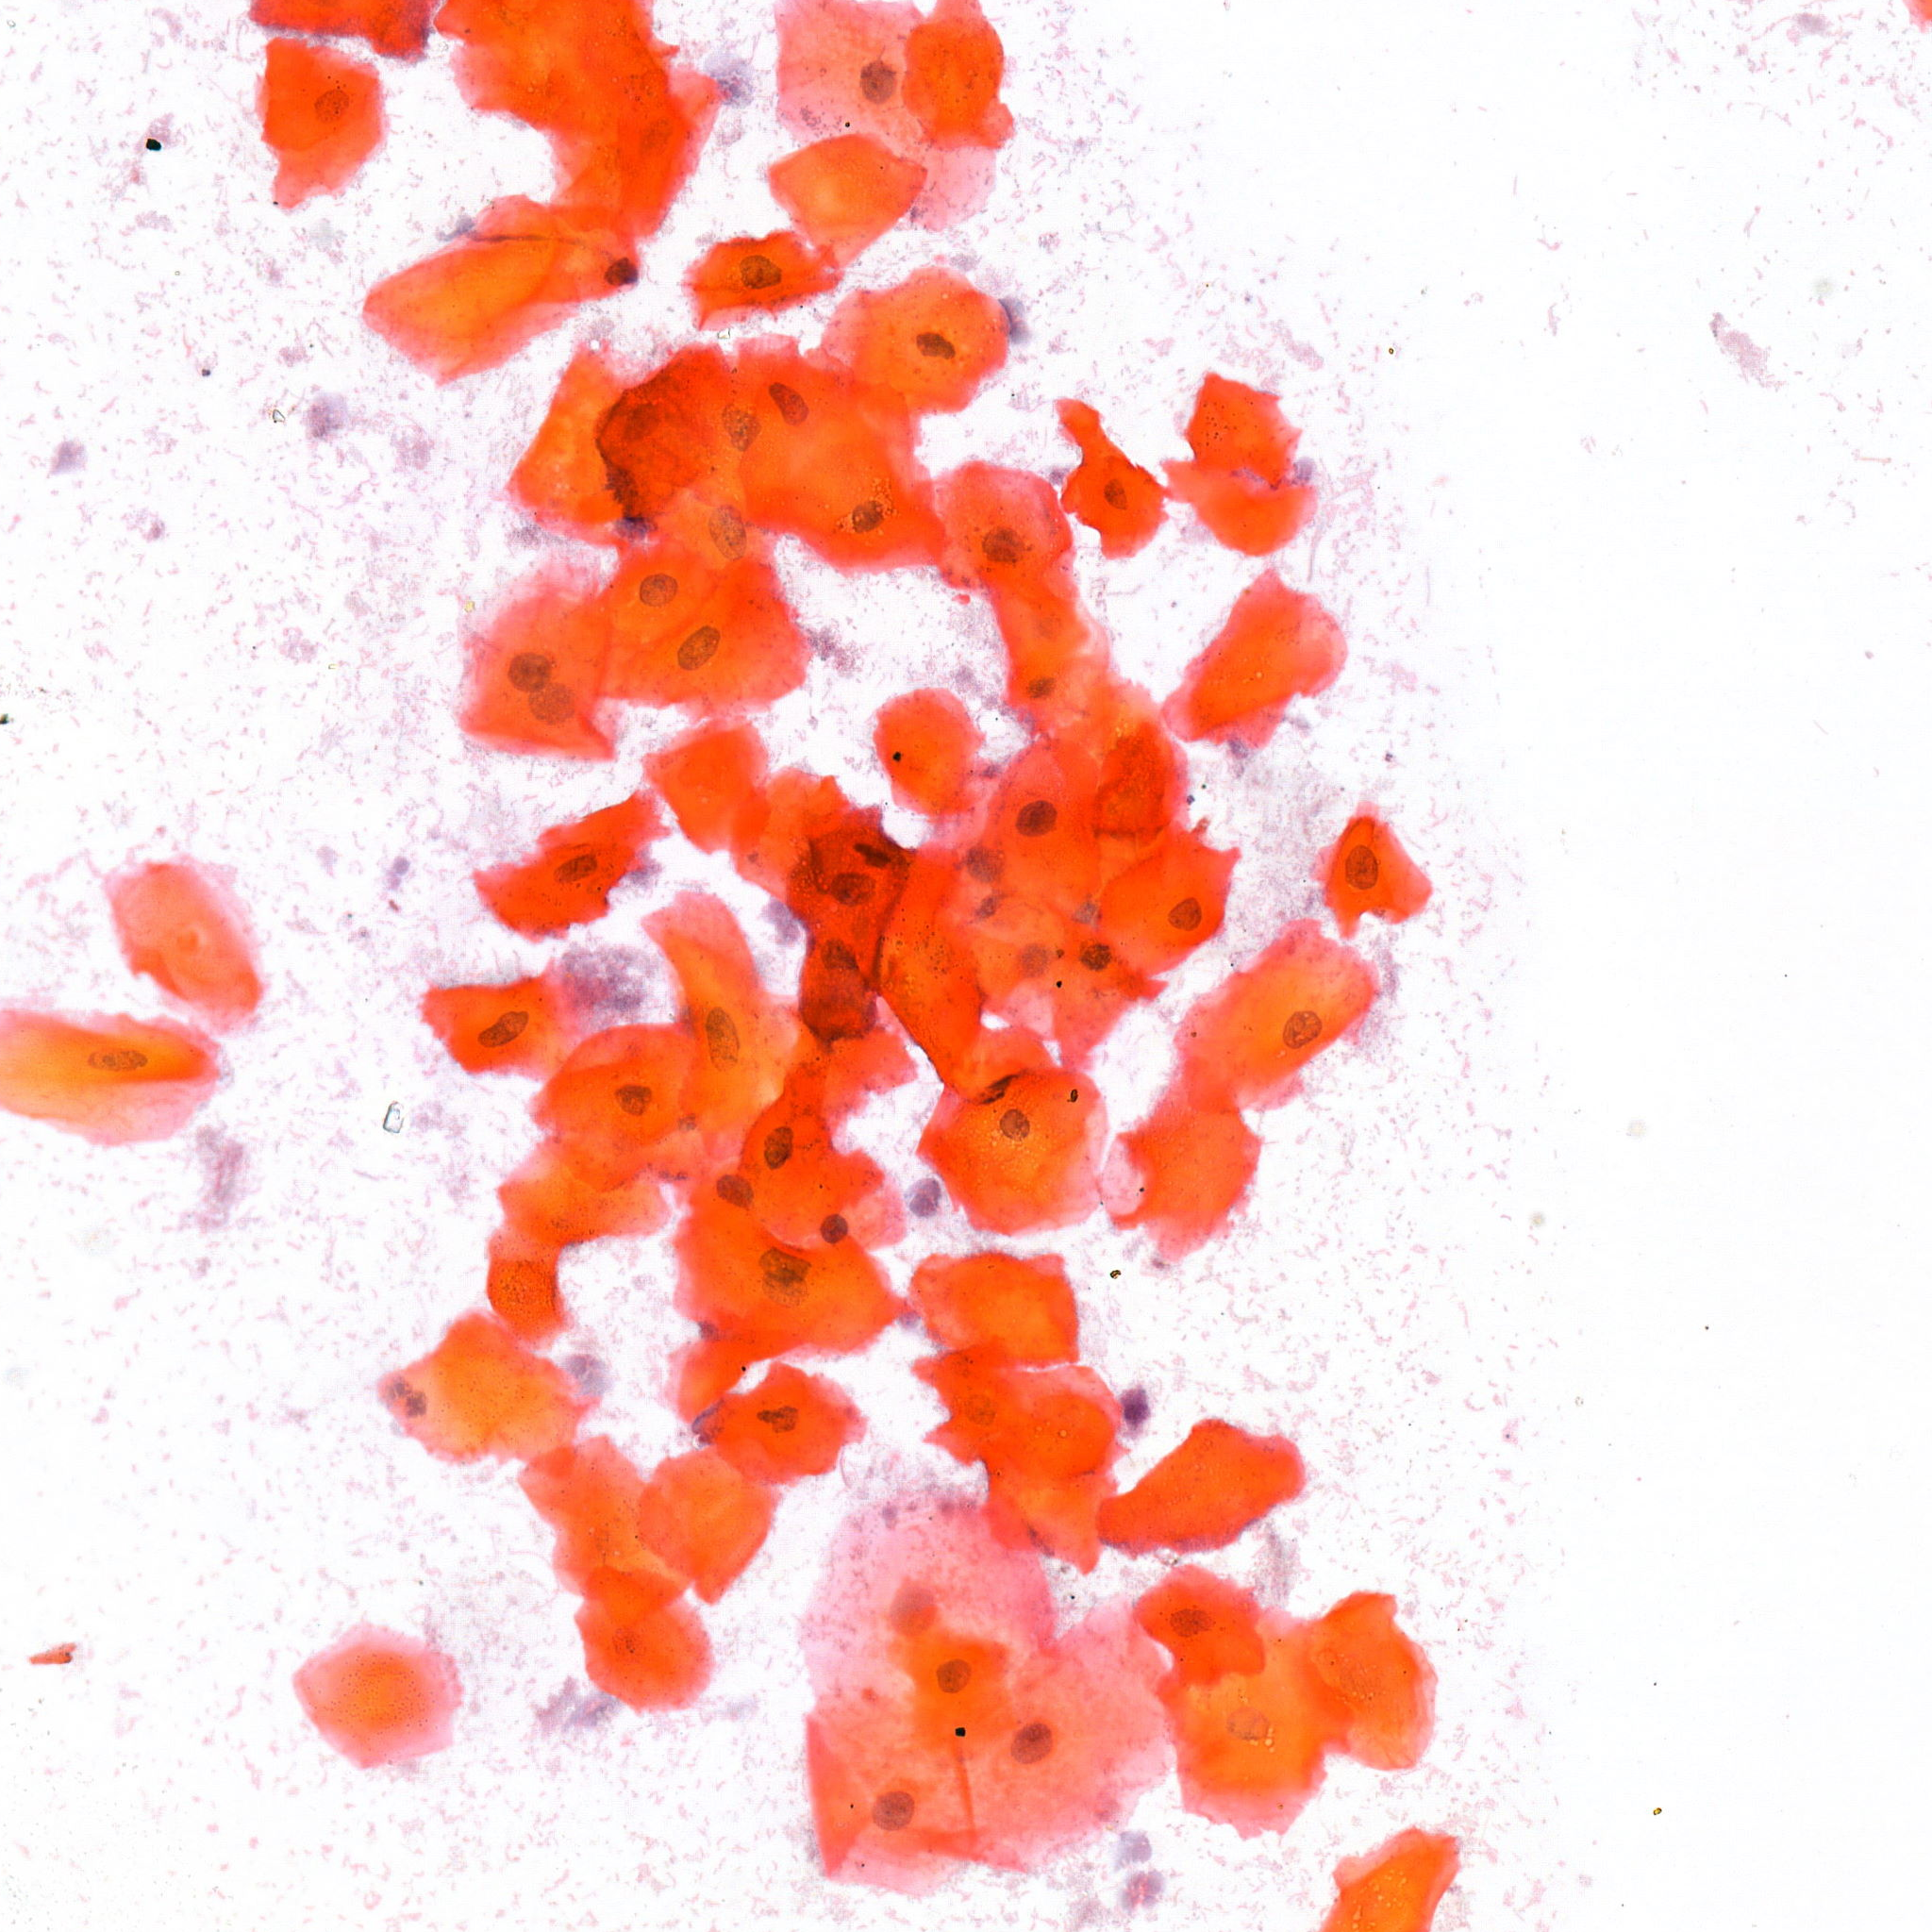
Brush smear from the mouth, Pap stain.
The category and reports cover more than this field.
The sample was graded category I on a scale from I to IV: benign squamous cells without atypia.
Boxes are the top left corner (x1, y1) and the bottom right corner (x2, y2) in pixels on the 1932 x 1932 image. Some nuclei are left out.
Nuclei: x1=861, y1=59, x2=897, y2=105; x1=316, y1=90, x2=347, y2=123; x1=740, y1=255, x2=782, y2=289; x1=608, y1=259, x2=637, y2=285; x1=914, y1=333, x2=955, y2=360; x1=769, y1=383, x2=808, y2=423; x1=724, y1=407, x2=760, y2=448; x1=1106, y1=479, x2=1127, y2=509; x1=852, y1=499, x2=884, y2=533; x1=709, y1=506, x2=745, y2=560; x1=985, y1=525, x2=1026, y2=564; x1=641, y1=575, x2=677, y2=607; x1=679, y1=626, x2=720, y2=673; x1=508, y1=653, x2=553, y2=692; x1=1028, y1=678, x2=1056, y2=698; x1=531, y1=683, x2=574, y2=723; x1=1016, y1=801, x2=1058, y2=837; x1=968, y1=848, x2=1007, y2=878; x1=1345, y1=844, x2=1378, y2=891; x1=550, y1=852, x2=598, y2=885; x1=830, y1=872, x2=876, y2=908; x1=1073, y1=904, x2=1103, y2=924; x1=1165, y1=895, x2=1203, y2=932; x1=1082, y1=941, x2=1113, y2=970; x1=1018, y1=946, x2=1048, y2=977; x1=479, y1=1010, x2=530, y2=1046; x1=1283, y1=1010, x2=1324, y2=1050; x1=706, y1=1010, x2=737, y2=1067; x1=88, y1=1050, x2=150, y2=1073; x1=613, y1=1084, x2=652, y2=1116; x1=997, y1=1108, x2=1032, y2=1141; x1=762, y1=1126, x2=793, y2=1170; x1=715, y1=1173, x2=754, y2=1207; x1=821, y1=1215, x2=849, y2=1243; x1=760, y1=1249, x2=809, y2=1281; x1=758, y1=1272, x2=810, y2=1306; x1=404, y1=1392, x2=427, y2=1420; x1=965, y1=1394, x2=997, y2=1424; x1=773, y1=1407, x2=796, y2=1431; x1=1171, y1=1610, x2=1214, y2=1635; x1=936, y1=1657, x2=972, y2=1694; x1=1224, y1=1708, x2=1272, y2=1740; x1=1010, y1=1723, x2=1054, y2=1765; x1=870, y1=1790, x2=915, y2=1832
Original report on the patient: Focal dense lymphocytic infiltrate with fibrosis.
Later read of this slide: Normal, cluster.